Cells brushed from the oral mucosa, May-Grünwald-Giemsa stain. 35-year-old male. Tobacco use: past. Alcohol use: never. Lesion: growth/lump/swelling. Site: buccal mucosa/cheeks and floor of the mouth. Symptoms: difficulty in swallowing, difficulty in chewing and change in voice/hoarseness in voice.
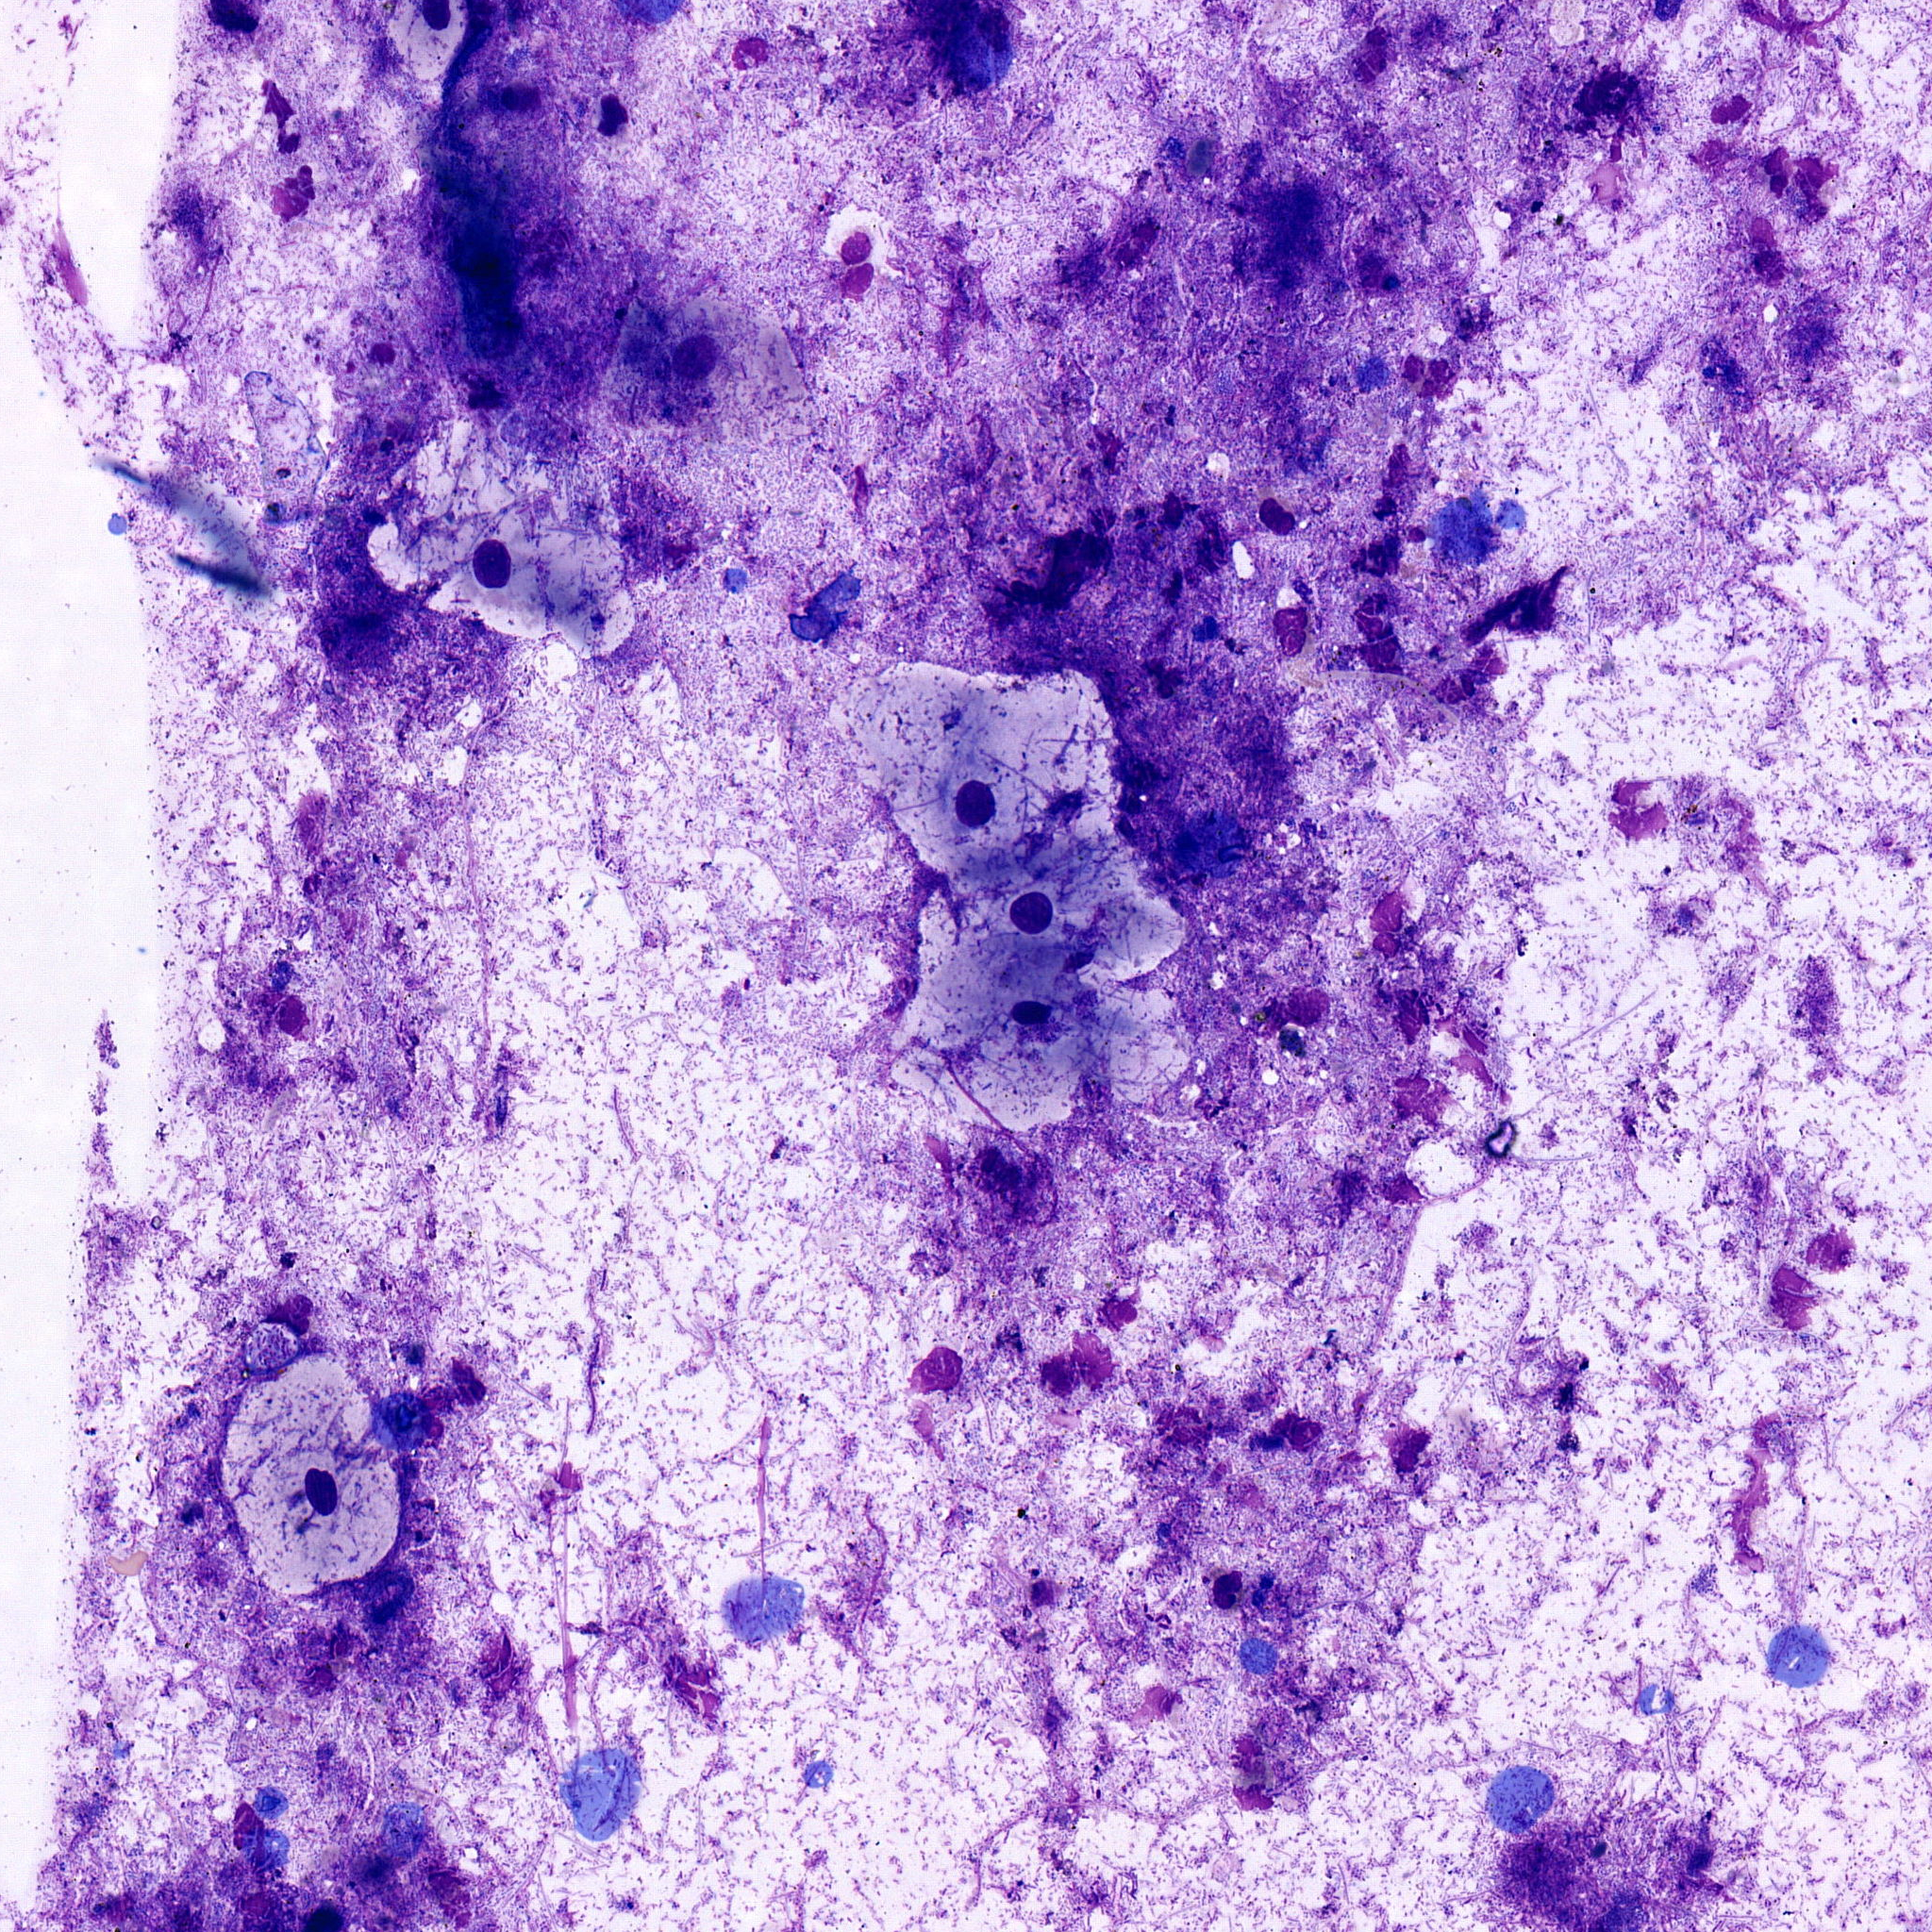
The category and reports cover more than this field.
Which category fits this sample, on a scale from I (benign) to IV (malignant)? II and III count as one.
Category I: normal or benign squamous epithelial cells, no cytological atypia.
Original report on the patient: Normal.
Later read of this slide: Normal.
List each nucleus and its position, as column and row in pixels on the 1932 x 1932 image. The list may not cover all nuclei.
Nuclei: column 435, row 14; column 233, row 17; column 521, row 98; column 694, row 356; column 1373, row 375; column 491, row 563; column 975, row 804; column 1031, row 912; column 1031, row 1012; column 320, row 1491